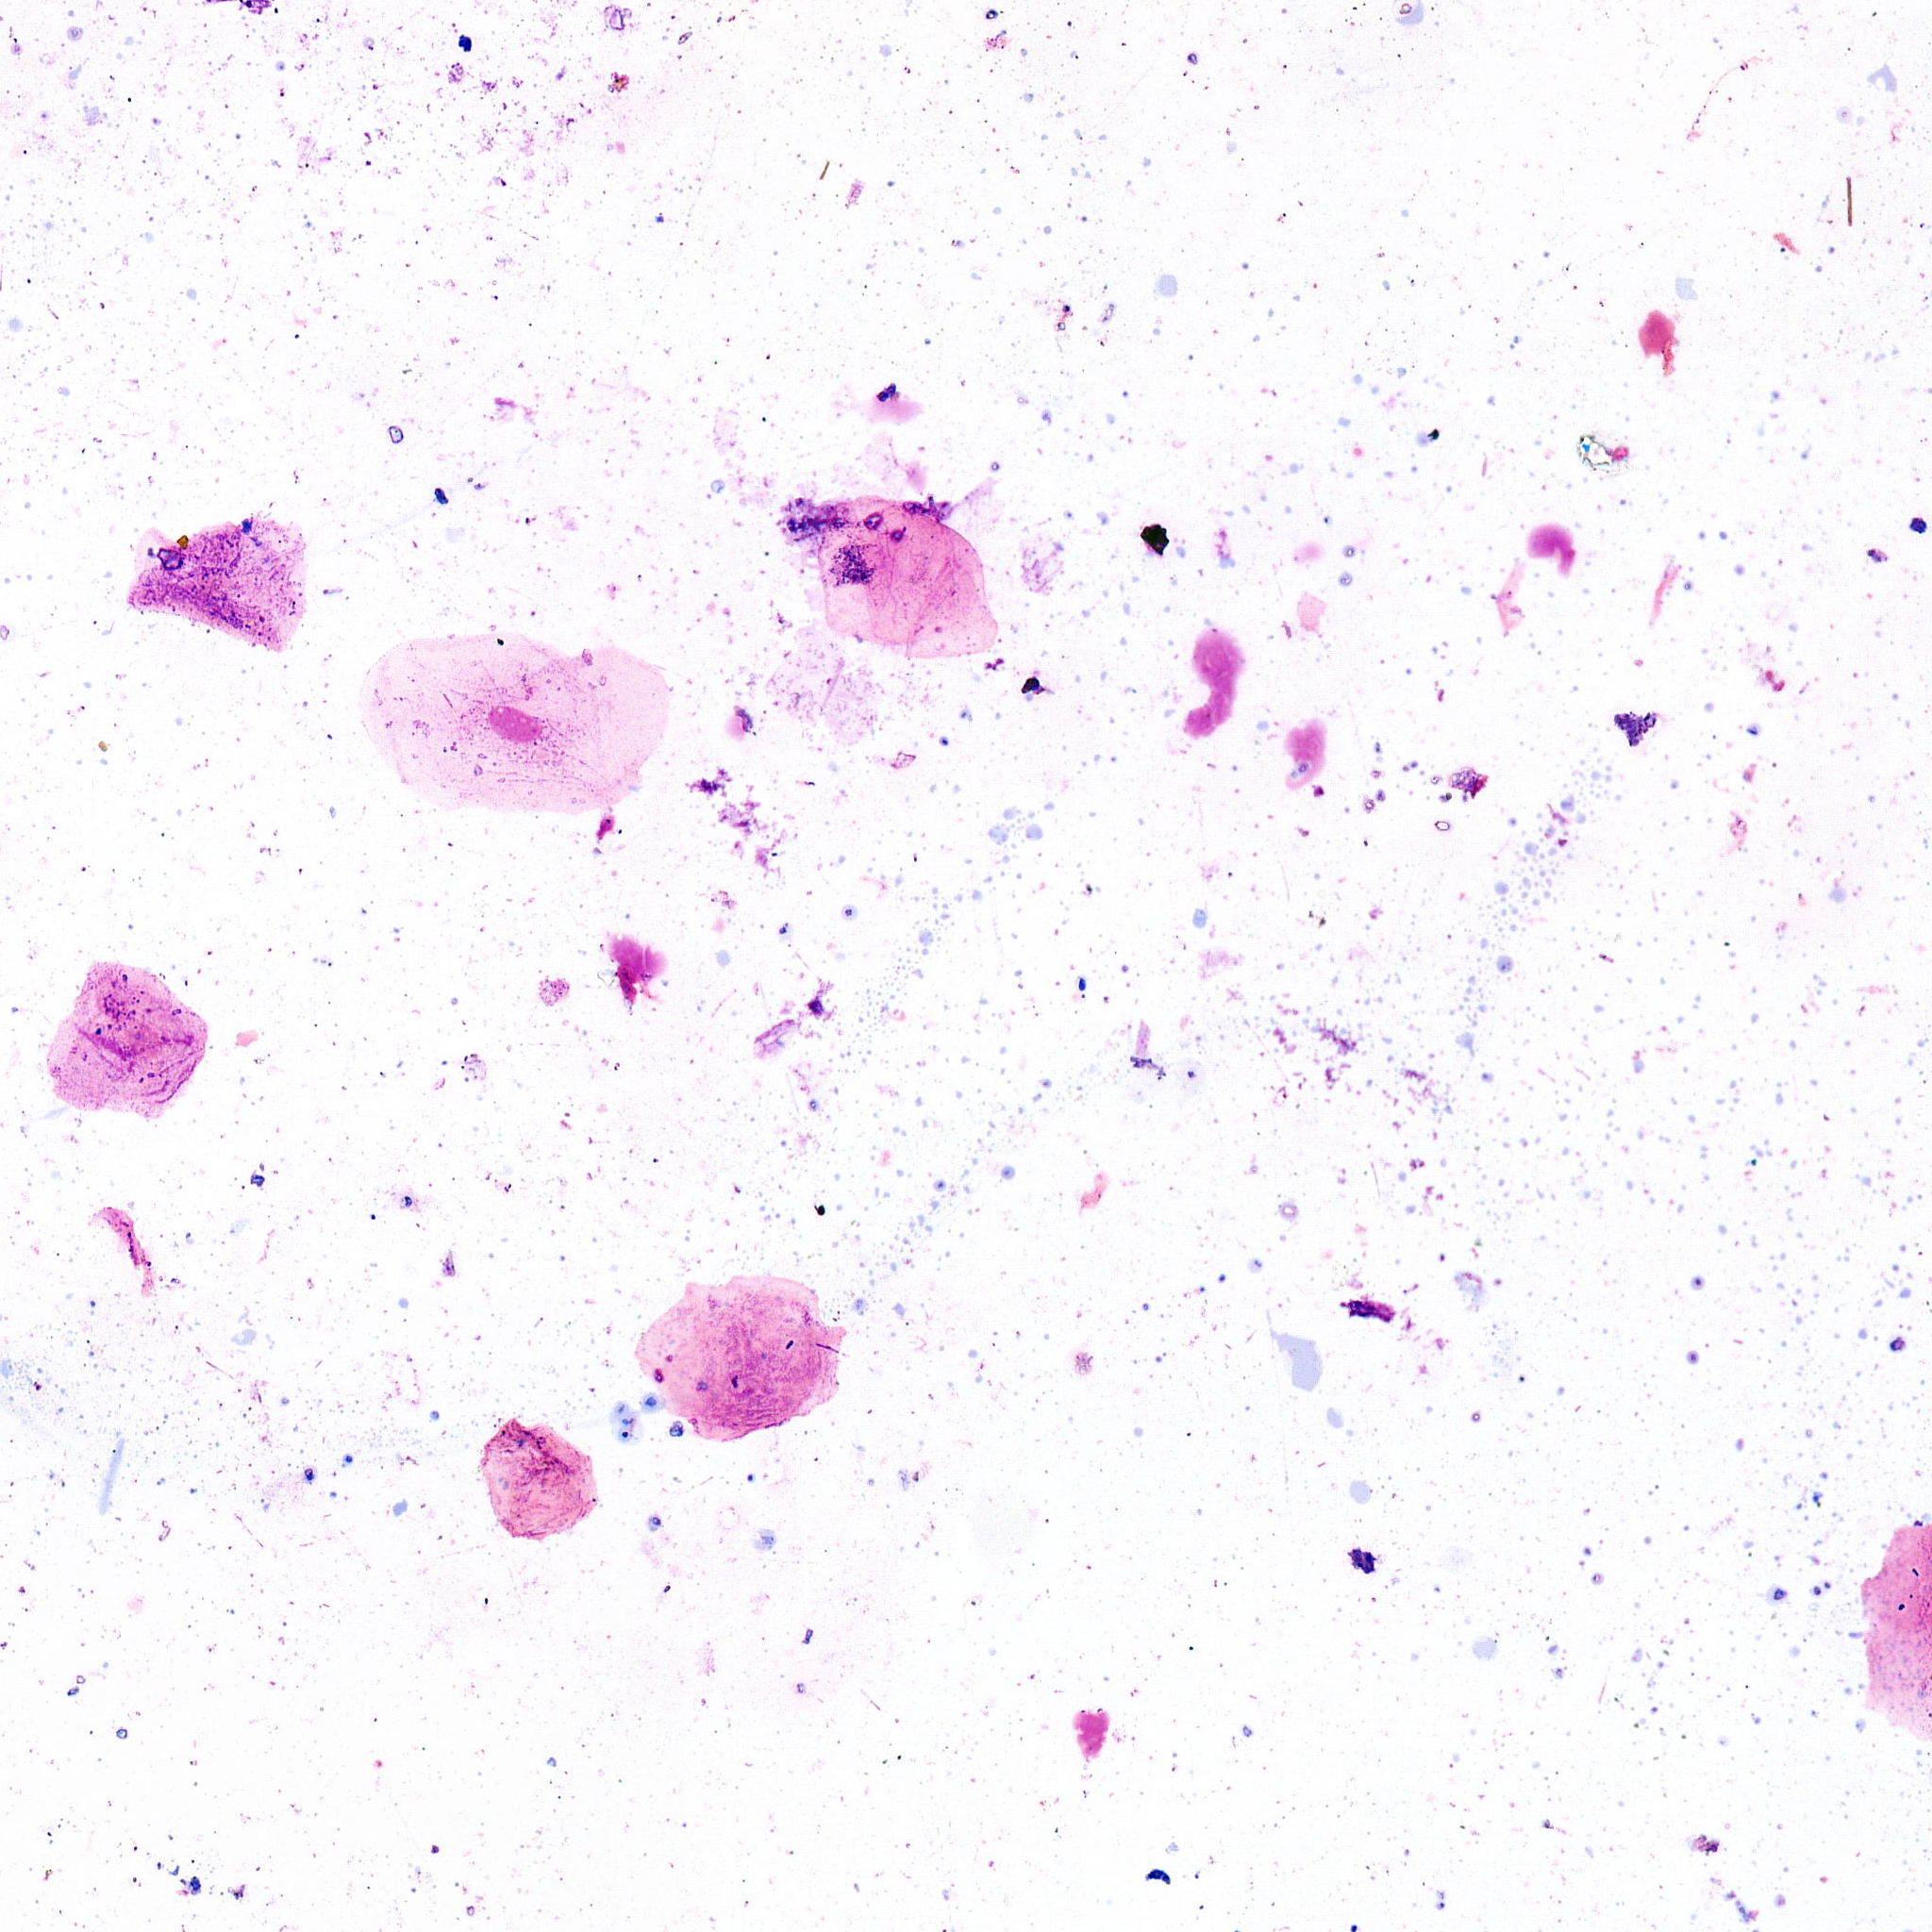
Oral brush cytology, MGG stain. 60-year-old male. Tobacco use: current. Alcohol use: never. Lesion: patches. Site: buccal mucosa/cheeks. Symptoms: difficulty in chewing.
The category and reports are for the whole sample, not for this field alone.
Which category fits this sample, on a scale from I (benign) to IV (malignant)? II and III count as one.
Category I: normal or benign squamous epithelial cells, no cytological atypia.
First report, for the patient: Normal.
Second report, for this slide: NILM.
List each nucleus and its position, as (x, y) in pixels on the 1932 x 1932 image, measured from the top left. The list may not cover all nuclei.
Nucleus at (516, 724)